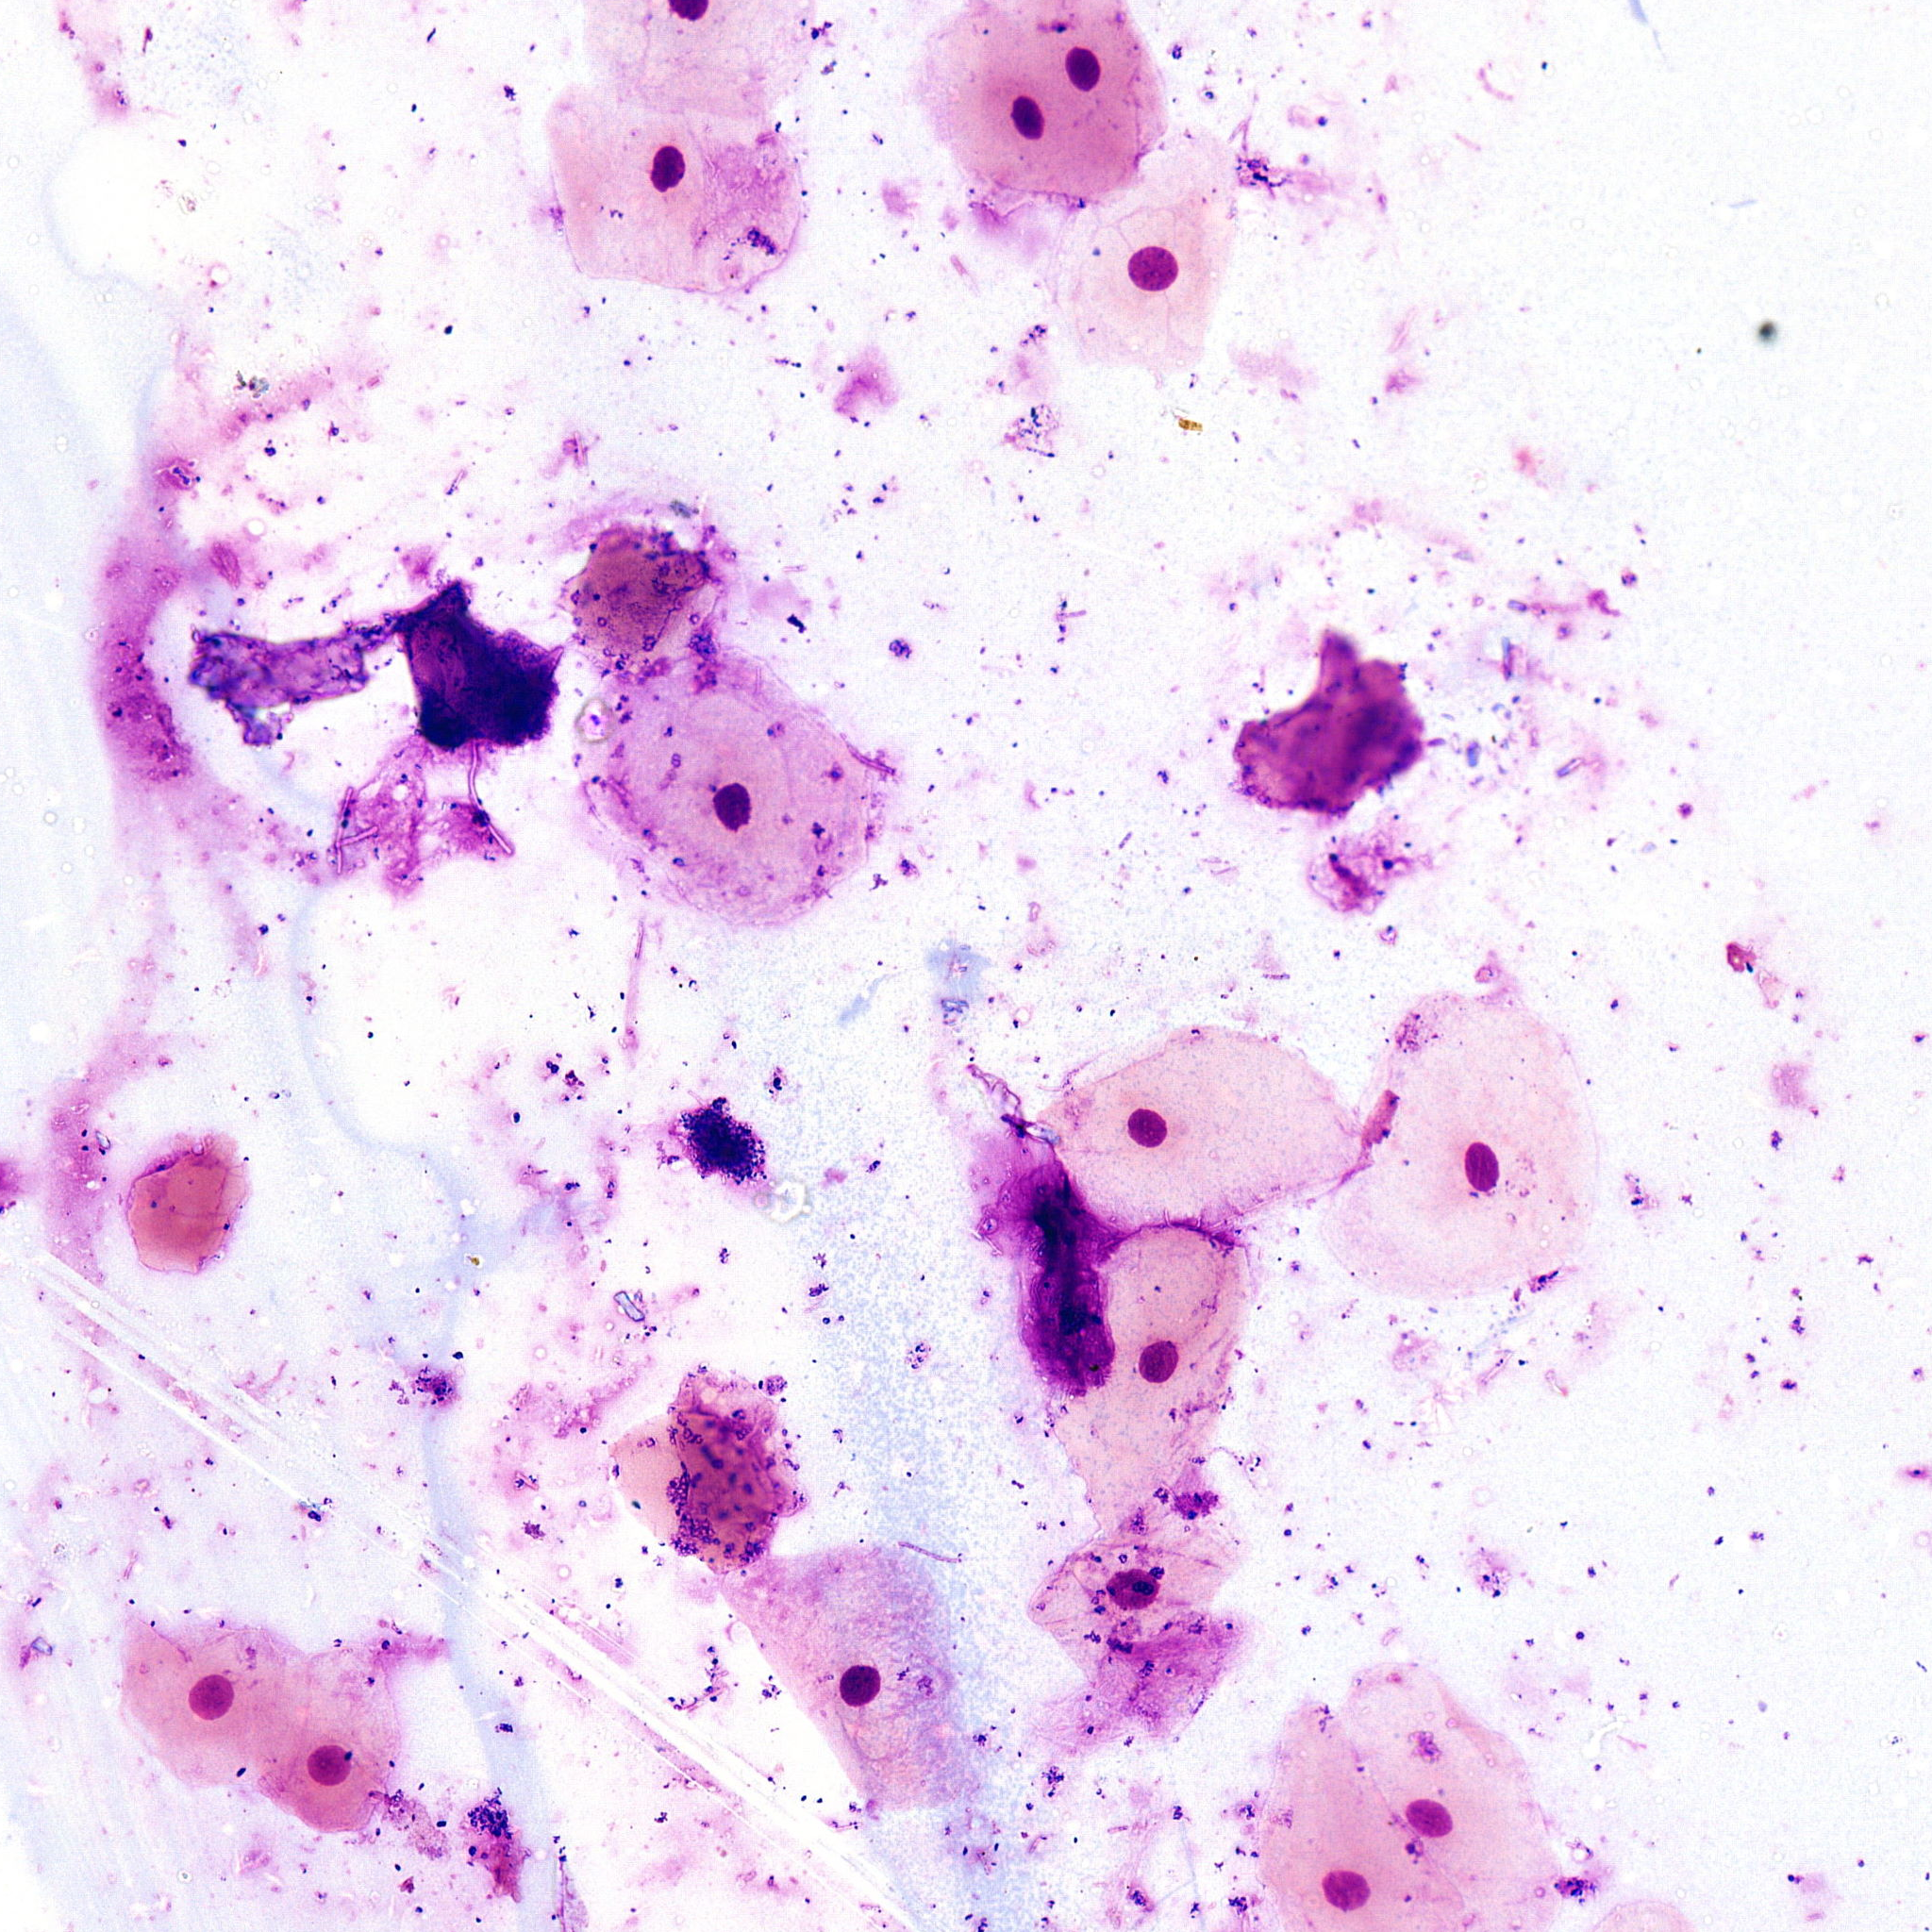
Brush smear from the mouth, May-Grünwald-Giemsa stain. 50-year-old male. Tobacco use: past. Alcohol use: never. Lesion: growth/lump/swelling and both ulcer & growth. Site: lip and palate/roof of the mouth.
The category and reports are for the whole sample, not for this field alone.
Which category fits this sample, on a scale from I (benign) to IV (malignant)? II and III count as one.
Category I: normal or benign squamous epithelial cells, no cytological atypia.
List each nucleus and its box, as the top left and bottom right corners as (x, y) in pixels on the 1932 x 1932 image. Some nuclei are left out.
Nuclei: (1065, 46), (1100, 91); (1009, 95), (1044, 140); (649, 145), (685, 192); (1127, 246), (1177, 291); (712, 782), (752, 831); (1126, 1108), (1166, 1147); (1464, 1141), (1499, 1191); (1138, 1341), (1177, 1382); (1106, 1568), (1158, 1610); (839, 1665), (880, 1707); (188, 1674), (233, 1720); (307, 1745), (352, 1785); (1406, 1798), (1452, 1837); (1321, 1870), (1370, 1911)
Patient's initial cytology report: Normal.
Review of this slide: Normal, smear quality, not good.